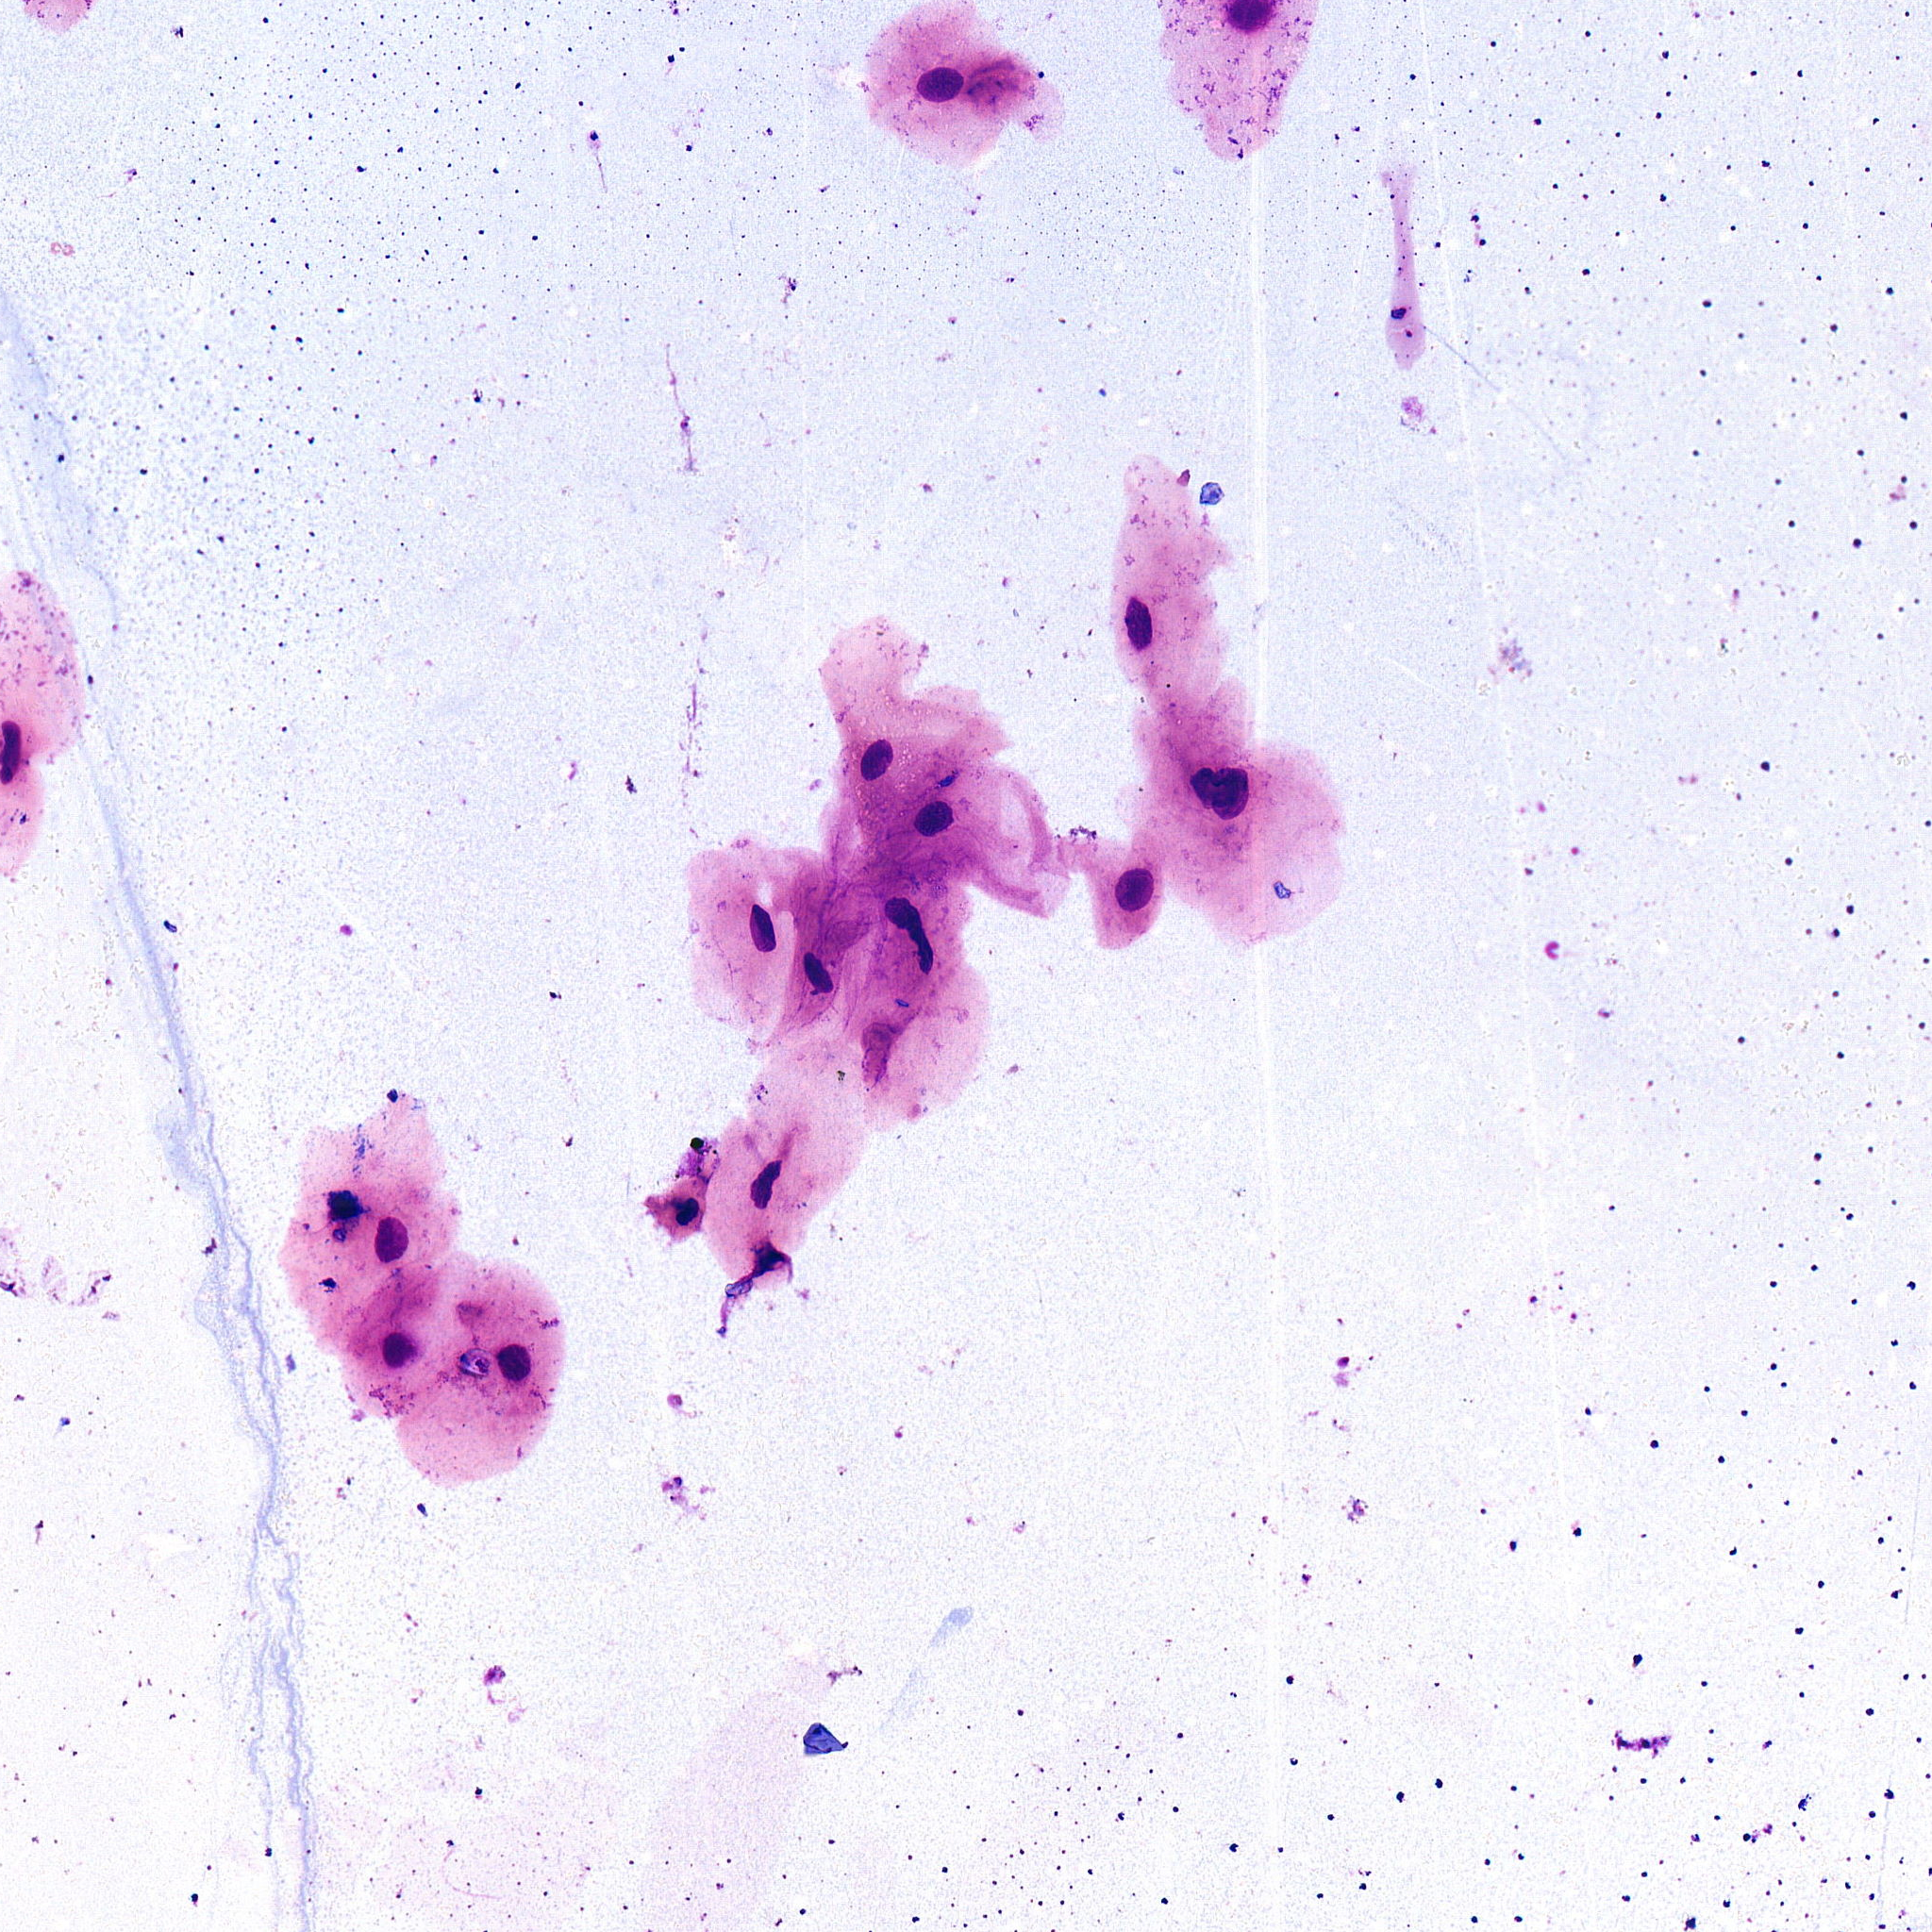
Oral exfoliative cytology (brush sample), May-Grünwald-Giemsa stain.
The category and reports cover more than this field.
The sample was graded category I on a scale from I to IV: normal or benign squamous epithelial cells, no cytological atypia.
Original report on the patient: Normal.
Later read of this slide: Normal.
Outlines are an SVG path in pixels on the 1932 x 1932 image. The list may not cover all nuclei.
Nucleus at d="M1226 9V23L1232 30L1242 36L1255 37L1273 25L1276 13V4L1274 0H1235Z"
Nucleus at d="M917 78L919 95L924 99L938 103H945L952 100L965 83L963 75L958 71L950 67L927 69Z"
Nucleus at d="M1126 602L1124 627L1128 642L1137 652H1143L1153 643V626L1149 608L1139 597L1131 596Z"
Nucleus at d="M860 761V772L863 779L867 782H872L878 779L890 769L895 759L896 750L887 739L880 738L866 750Z"
Nucleus at d="M1212 778L1211 804L1216 811L1224 819L1234 818L1244 808L1249 800L1247 774L1241 768L1221 769Z"
Nucleus at d="M915 818L917 832L924 837H929L945 829L953 822L955 813L952 808L944 801H934L924 805L918 811Z"
Nucleus at d="M1114 887L1115 901L1118 907L1127 913L1135 912L1142 908L1151 899L1155 891L1154 877L1146 868H1134L1124 871L1116 879Z"
Nucleus at d="M749 913V934L753 944L758 951L764 953L771 952L777 942L776 932L771 914L758 903H756L751 908Z"
Nucleus at d="M801 959L802 966L810 984L818 991L830 994L835 988L834 980L830 972L822 965L817 956L813 952L808 951Z"
Nucleus at d="M375 1224V1251L379 1260L383 1263H390L401 1257L409 1242V1233L404 1223L395 1216H386L379 1219Z"
Nucleus at d="M385 1341L384 1359L392 1368H399L408 1356V1341L402 1335H391Z"
Nucleus at d="M496 1356L497 1368L501 1375L508 1381L520 1384L531 1371L530 1353L520 1343H510L505 1346Z"